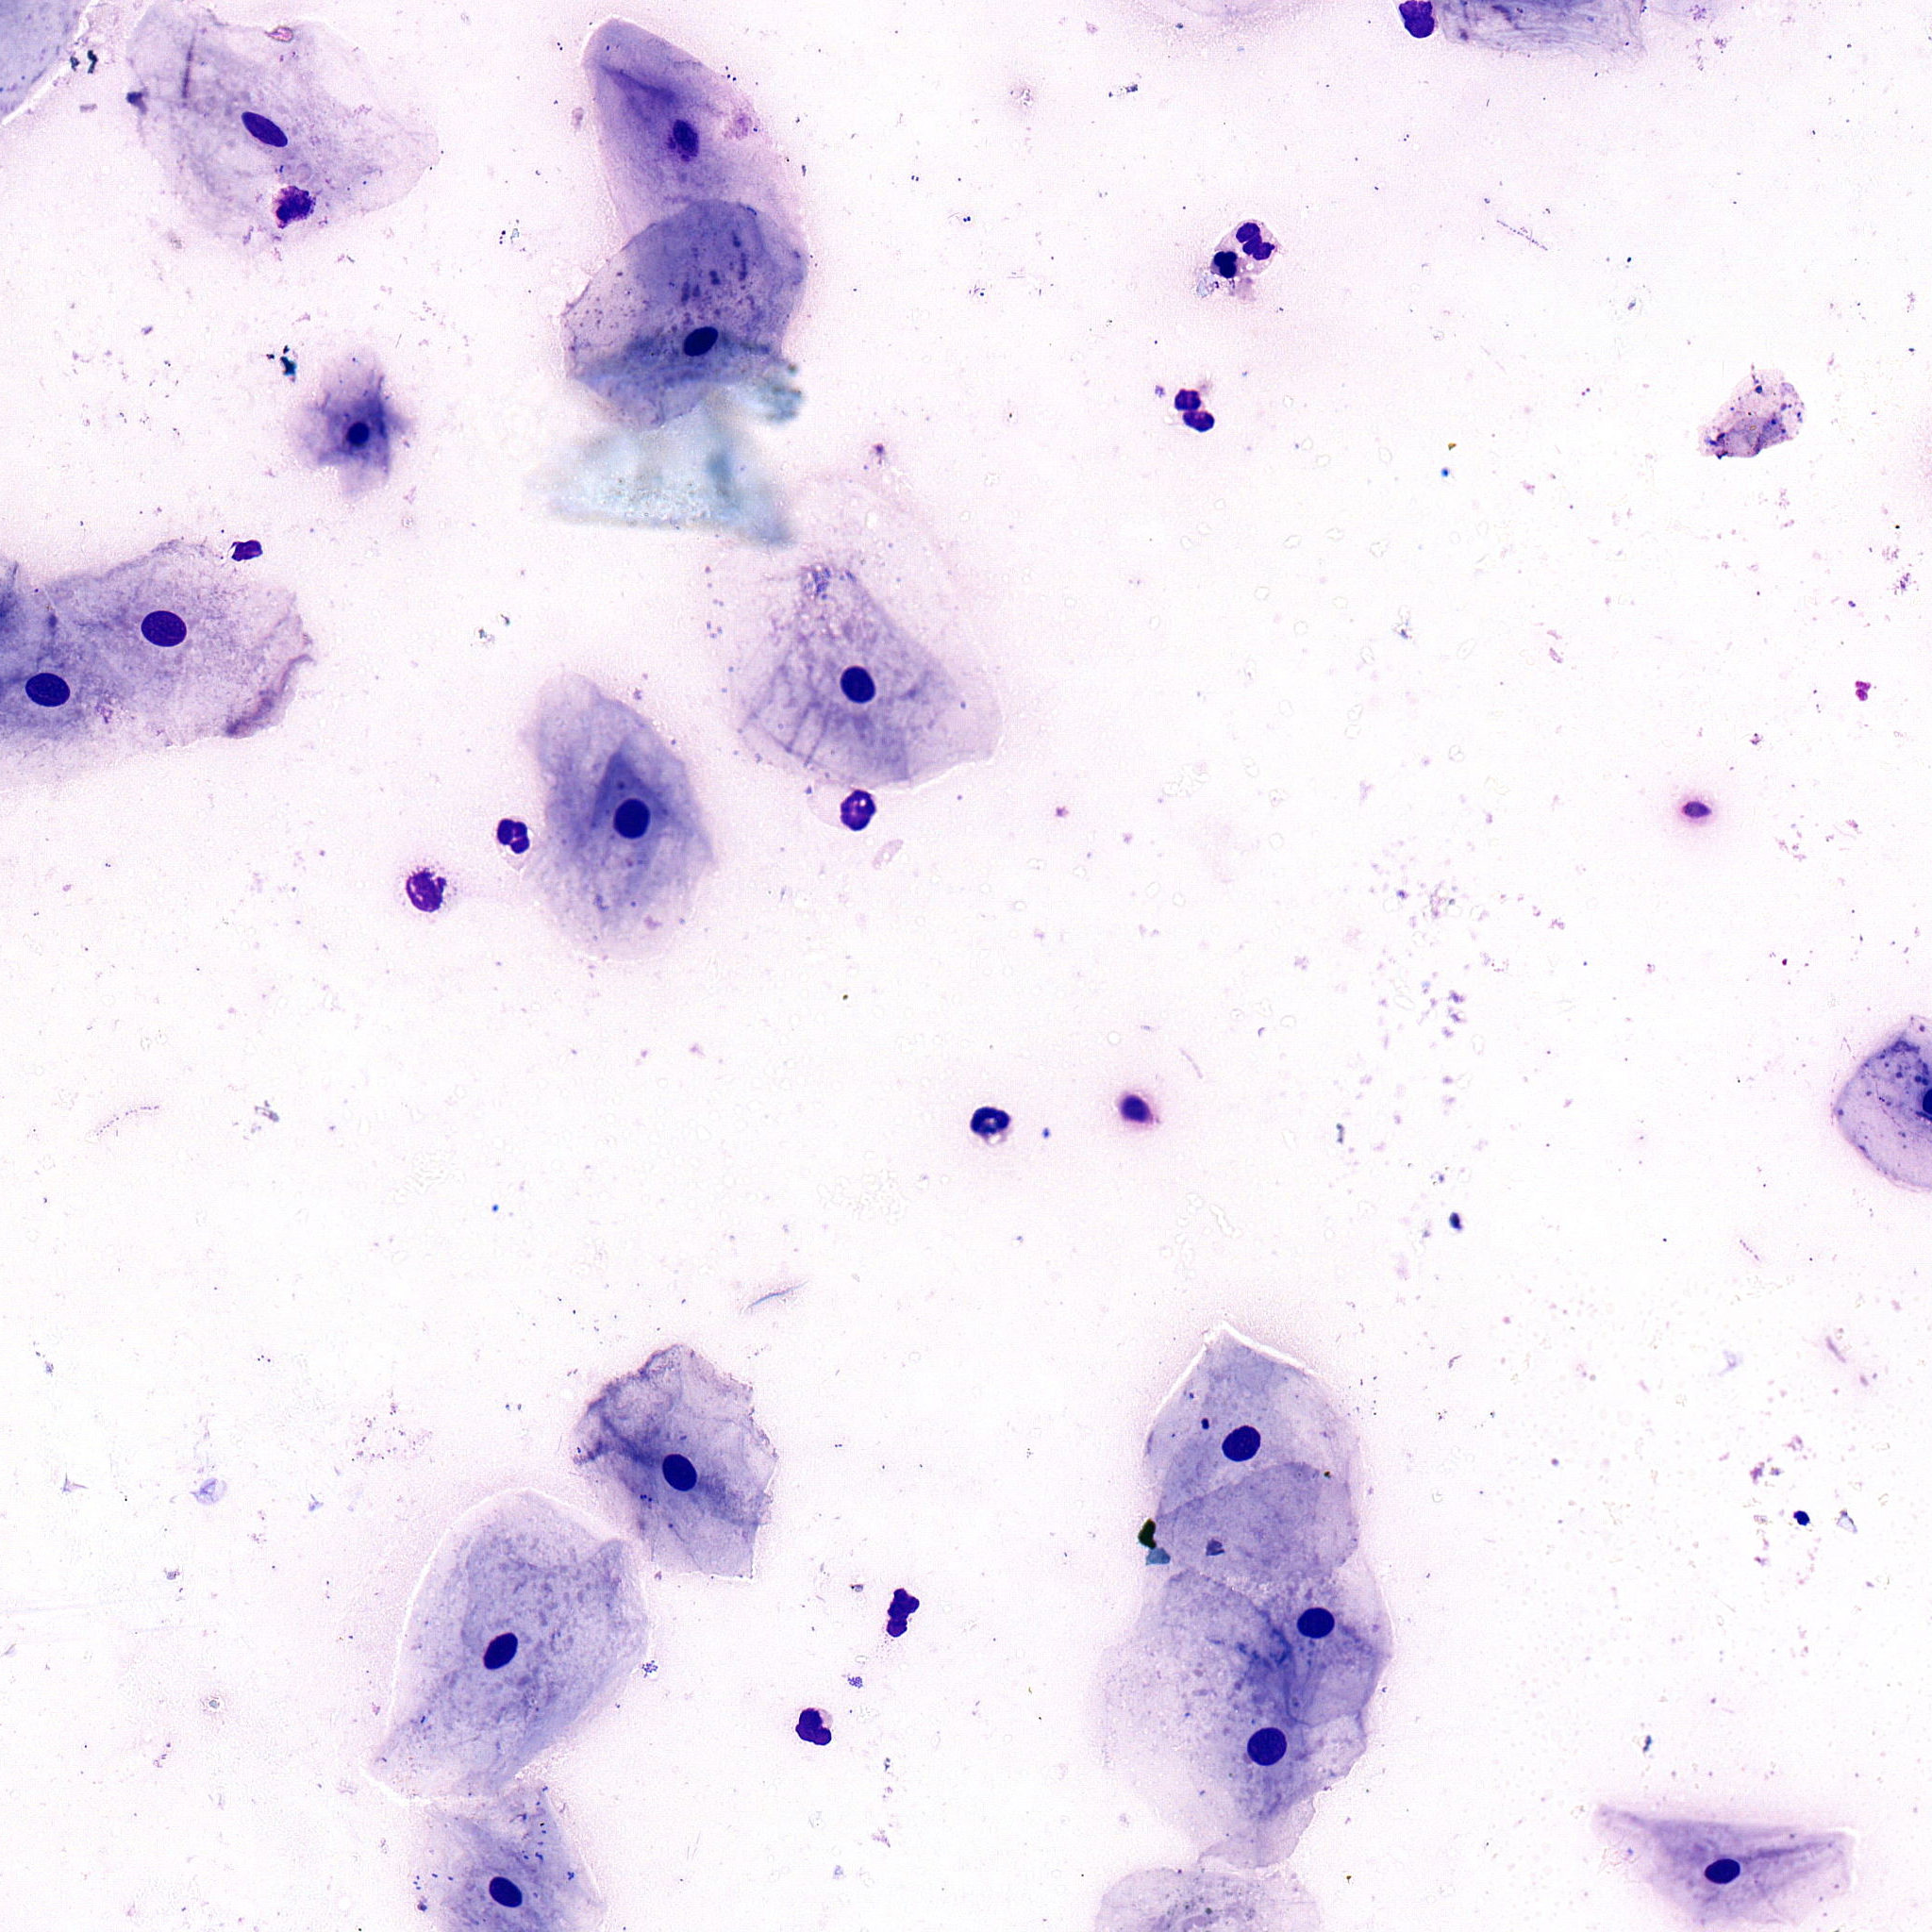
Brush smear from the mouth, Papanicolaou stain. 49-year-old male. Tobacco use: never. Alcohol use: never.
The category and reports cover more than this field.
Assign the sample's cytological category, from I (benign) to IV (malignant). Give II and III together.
Category I: benign squamous cells without atypia.
Original report on the patient: Normal.
Later read of this slide: NILM.
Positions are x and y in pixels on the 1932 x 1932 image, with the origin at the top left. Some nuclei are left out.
Nuclei: x=265, y=129; x=687, y=138; x=701, y=341; x=163, y=628; x=857, y=685; x=48, y=690; x=631, y=819; x=1241, y=1443; x=680, y=1472; x=1316, y=1622; x=500, y=1651; x=1267, y=1747; x=1722, y=1871; x=506, y=1892